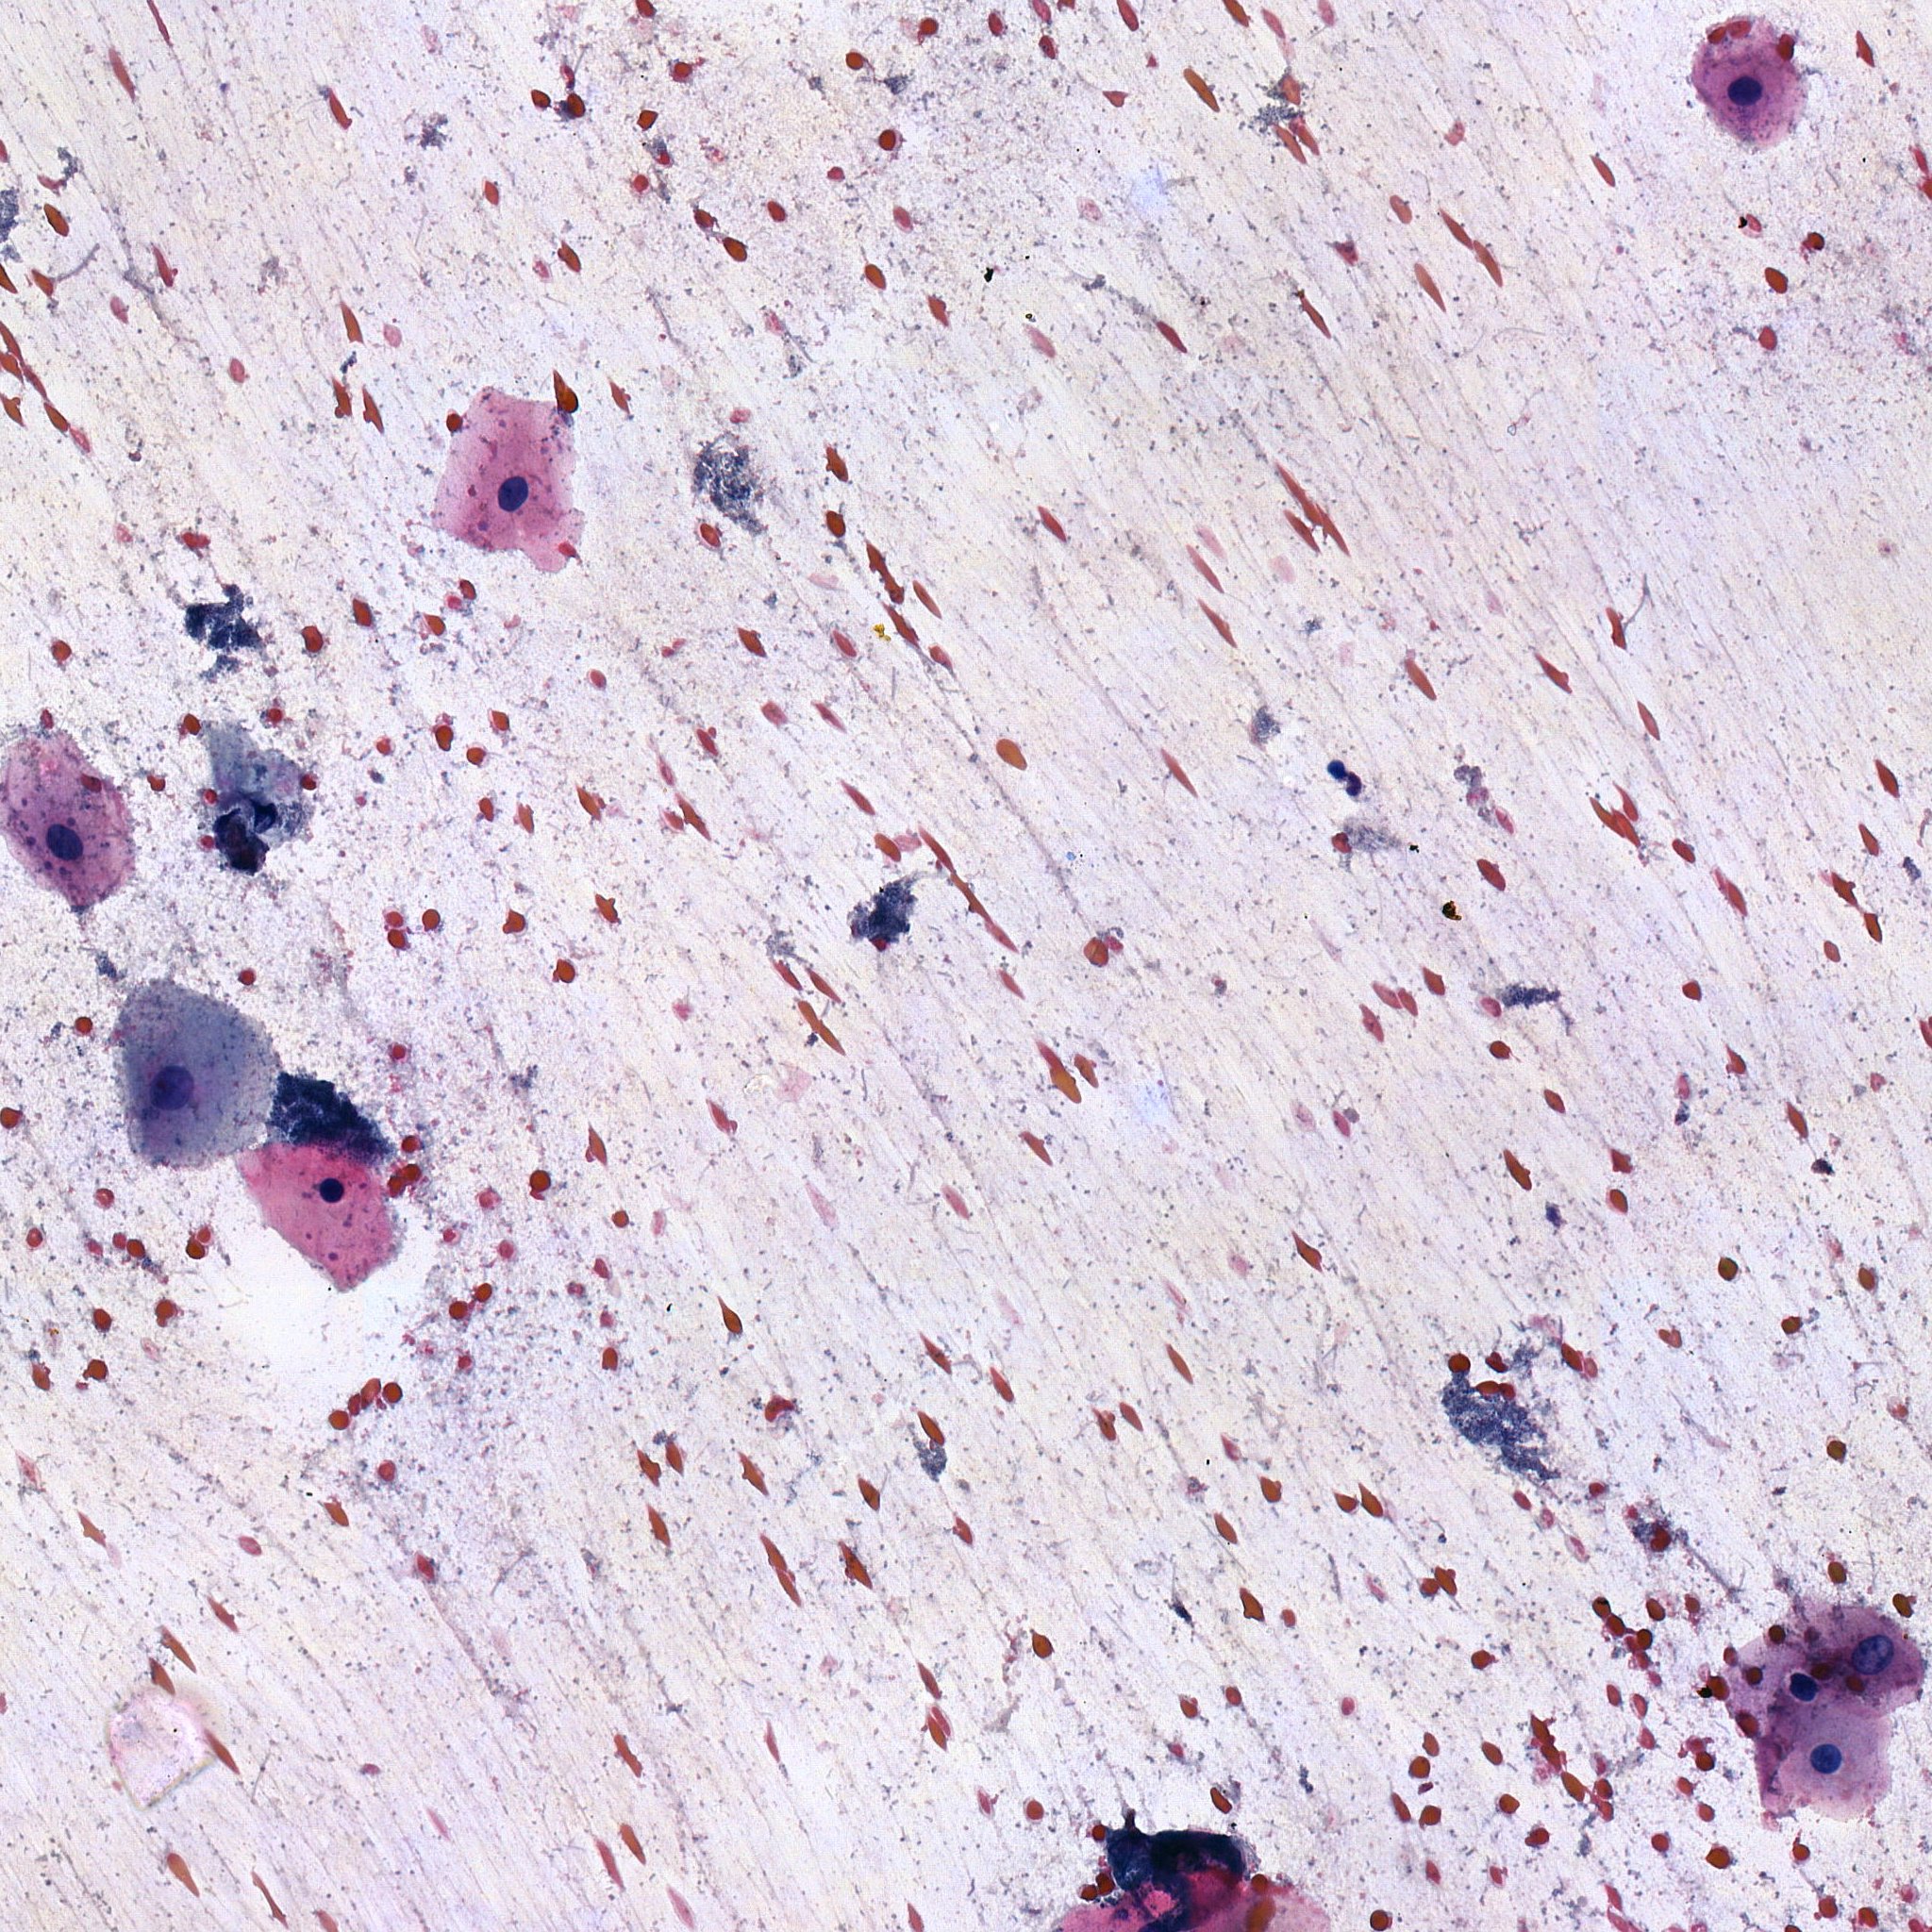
Brush smear from the mouth, Pap stain.
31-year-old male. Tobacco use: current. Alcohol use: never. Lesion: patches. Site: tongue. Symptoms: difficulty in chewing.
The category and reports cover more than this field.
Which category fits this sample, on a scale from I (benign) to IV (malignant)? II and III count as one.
Category I: normal or benign squamous epithelial cells, no cytological atypia.
Patient's initial cytology report: Normal.
Review of this slide: NILM.
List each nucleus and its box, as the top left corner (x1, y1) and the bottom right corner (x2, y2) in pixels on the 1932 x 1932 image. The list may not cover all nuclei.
Nuclei: x1=1726, y1=75, x2=1763, y2=107; x1=496, y1=475, x2=529, y2=512; x1=45, y1=824, x2=83, y2=860; x1=149, y1=1064, x2=195, y2=1110; x1=316, y1=1177, x2=344, y2=1203; x1=1851, y1=1636, x2=1893, y2=1674; x1=1788, y1=1673, x2=1818, y2=1702; x1=1809, y1=1742, x2=1842, y2=1774